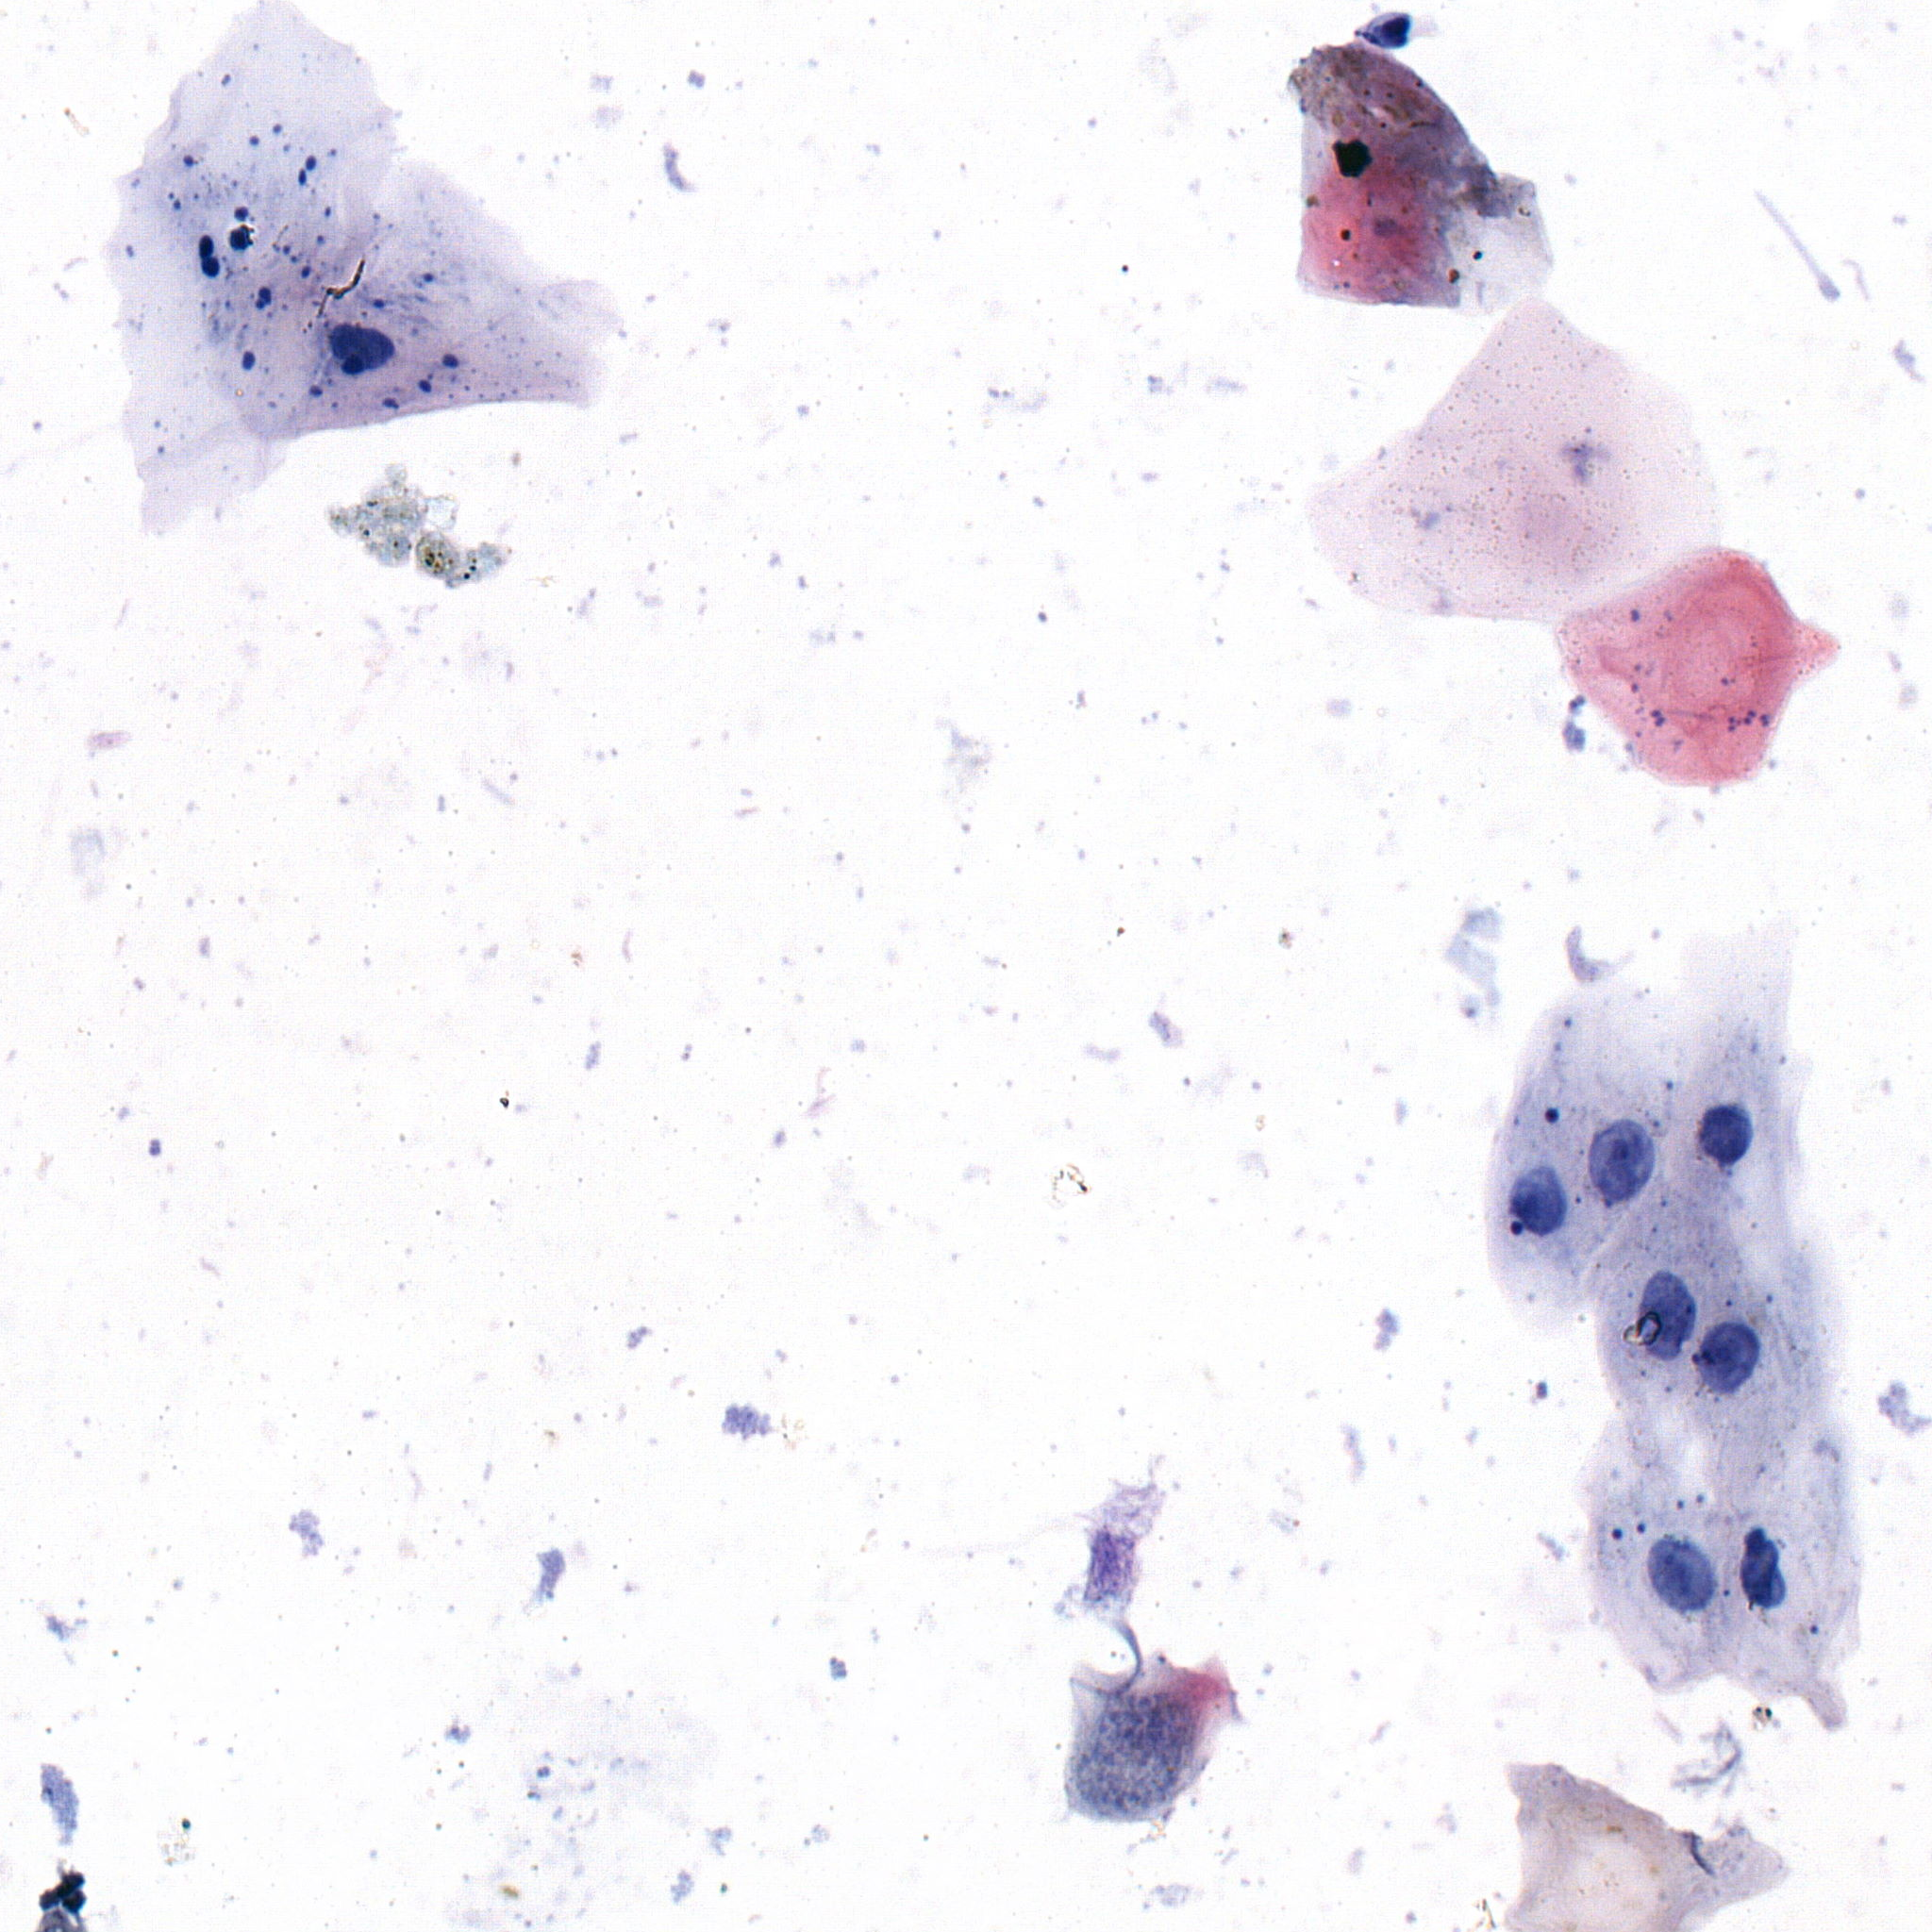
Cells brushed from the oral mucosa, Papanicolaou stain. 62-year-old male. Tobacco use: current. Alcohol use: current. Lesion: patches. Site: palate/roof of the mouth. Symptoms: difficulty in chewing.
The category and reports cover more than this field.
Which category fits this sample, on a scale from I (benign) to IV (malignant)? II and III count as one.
Category I: benign squamous cells without atypia.
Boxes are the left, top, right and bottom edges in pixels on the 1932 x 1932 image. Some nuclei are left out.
Nuclei: left=1332, top=139, right=1372, bottom=178; left=328, top=325, right=394, bottom=373; left=1699, top=1107, right=1748, bottom=1163; left=1592, top=1121, right=1653, bottom=1197; left=1510, top=1169, right=1563, bottom=1235; left=1641, top=1272, right=1694, bottom=1357; left=1701, top=1323, right=1755, bottom=1391; left=1740, top=1529, right=1783, bottom=1607; left=1650, top=1542, right=1715, bottom=1609
First report, for the patient: Normal.
Second report, for this slide: NILM.